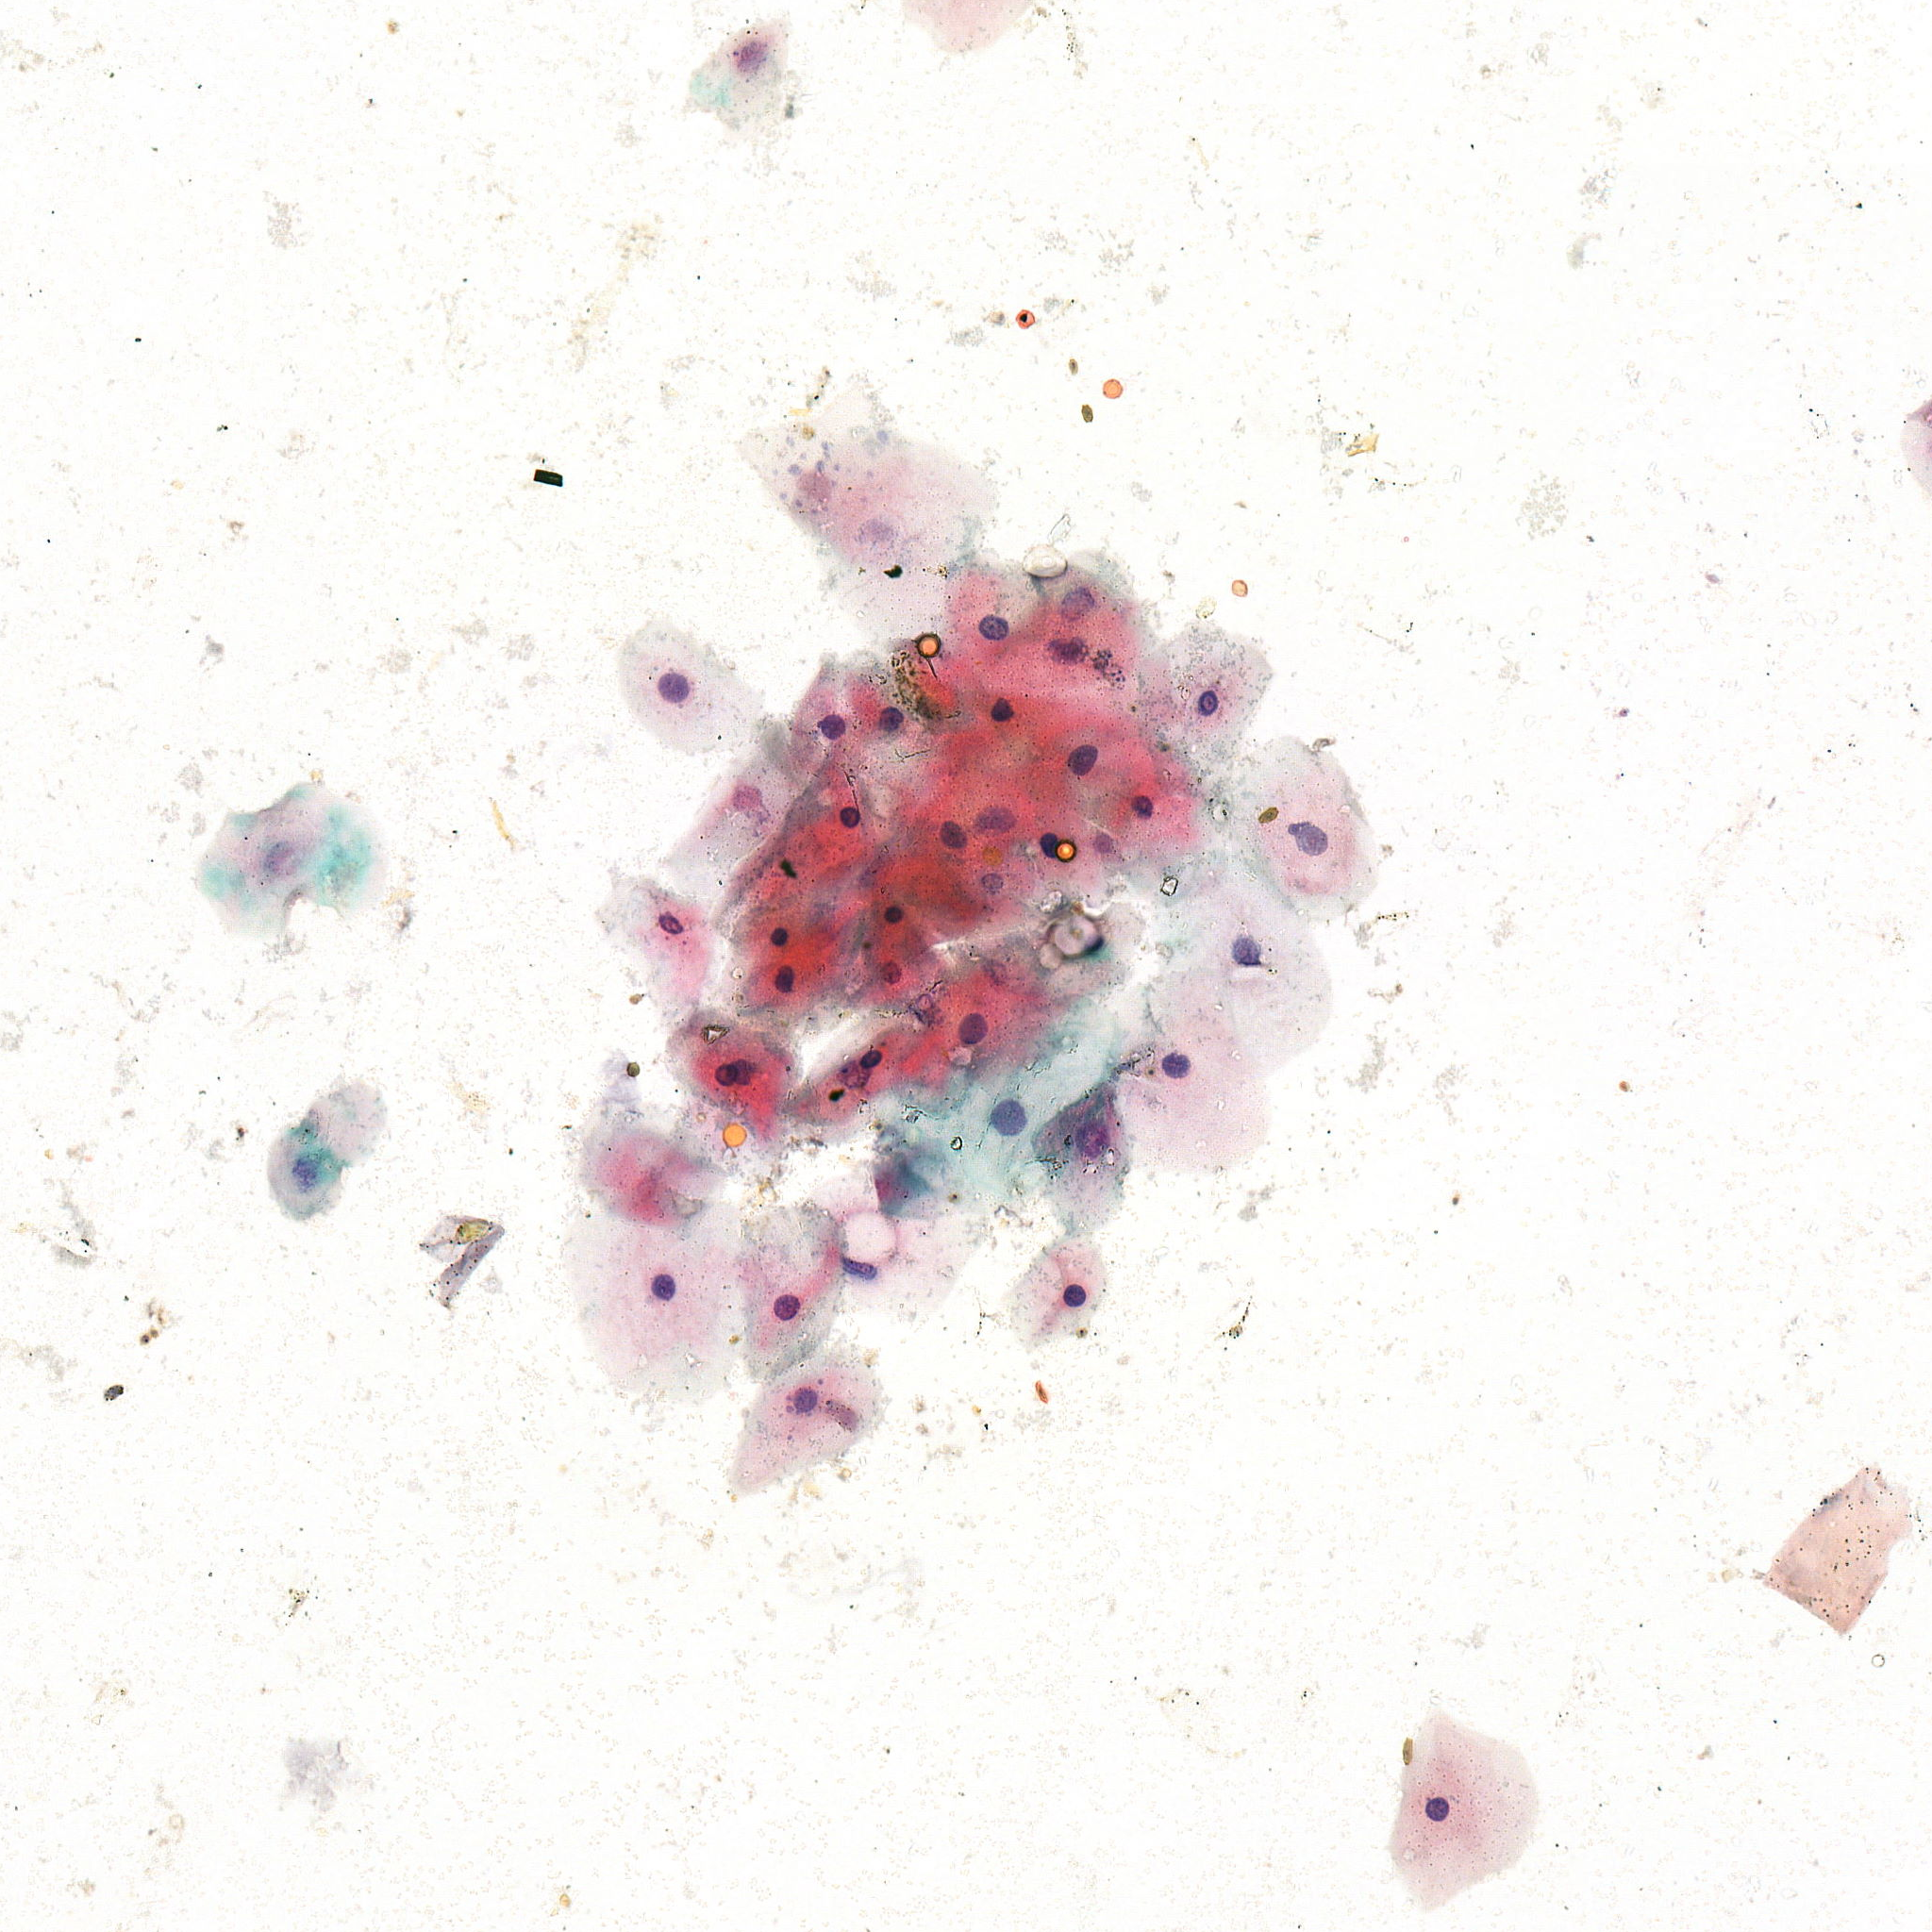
Brush smear from the mouth, Pap stain.
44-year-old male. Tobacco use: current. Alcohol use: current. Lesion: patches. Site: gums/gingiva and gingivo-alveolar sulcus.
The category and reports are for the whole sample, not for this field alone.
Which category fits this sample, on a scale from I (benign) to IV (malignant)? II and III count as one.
Category I: benign squamous cells without atypia.
First report, for the patient: Absence of atypical or abnormal cells.
Second report, for this slide: Normal.
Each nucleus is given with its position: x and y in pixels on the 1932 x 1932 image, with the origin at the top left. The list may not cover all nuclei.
Nuclei: x=1077, y=604; x=994, y=627; x=1067, y=651; x=674, y=688; x=1207, y=703; x=1003, y=710; x=892, y=719; x=832, y=727; x=1083, y=760; x=1141, y=808; x=850, y=818; x=994, y=820; x=953, y=834; x=1307, y=840; x=1103, y=843; x=993, y=884; x=894, y=914; x=671, y=923; x=779, y=937; x=1246, y=950; x=891, y=973; x=785, y=979; x=973, y=1029; x=1176, y=1066; x=744, y=1073; x=854, y=1074; x=726, y=1075; x=1008, y=1118; x=1094, y=1140; x=859, y=1268; x=663, y=1288; x=1074, y=1296; x=787, y=1307; x=805, y=1400; x=1438, y=1809